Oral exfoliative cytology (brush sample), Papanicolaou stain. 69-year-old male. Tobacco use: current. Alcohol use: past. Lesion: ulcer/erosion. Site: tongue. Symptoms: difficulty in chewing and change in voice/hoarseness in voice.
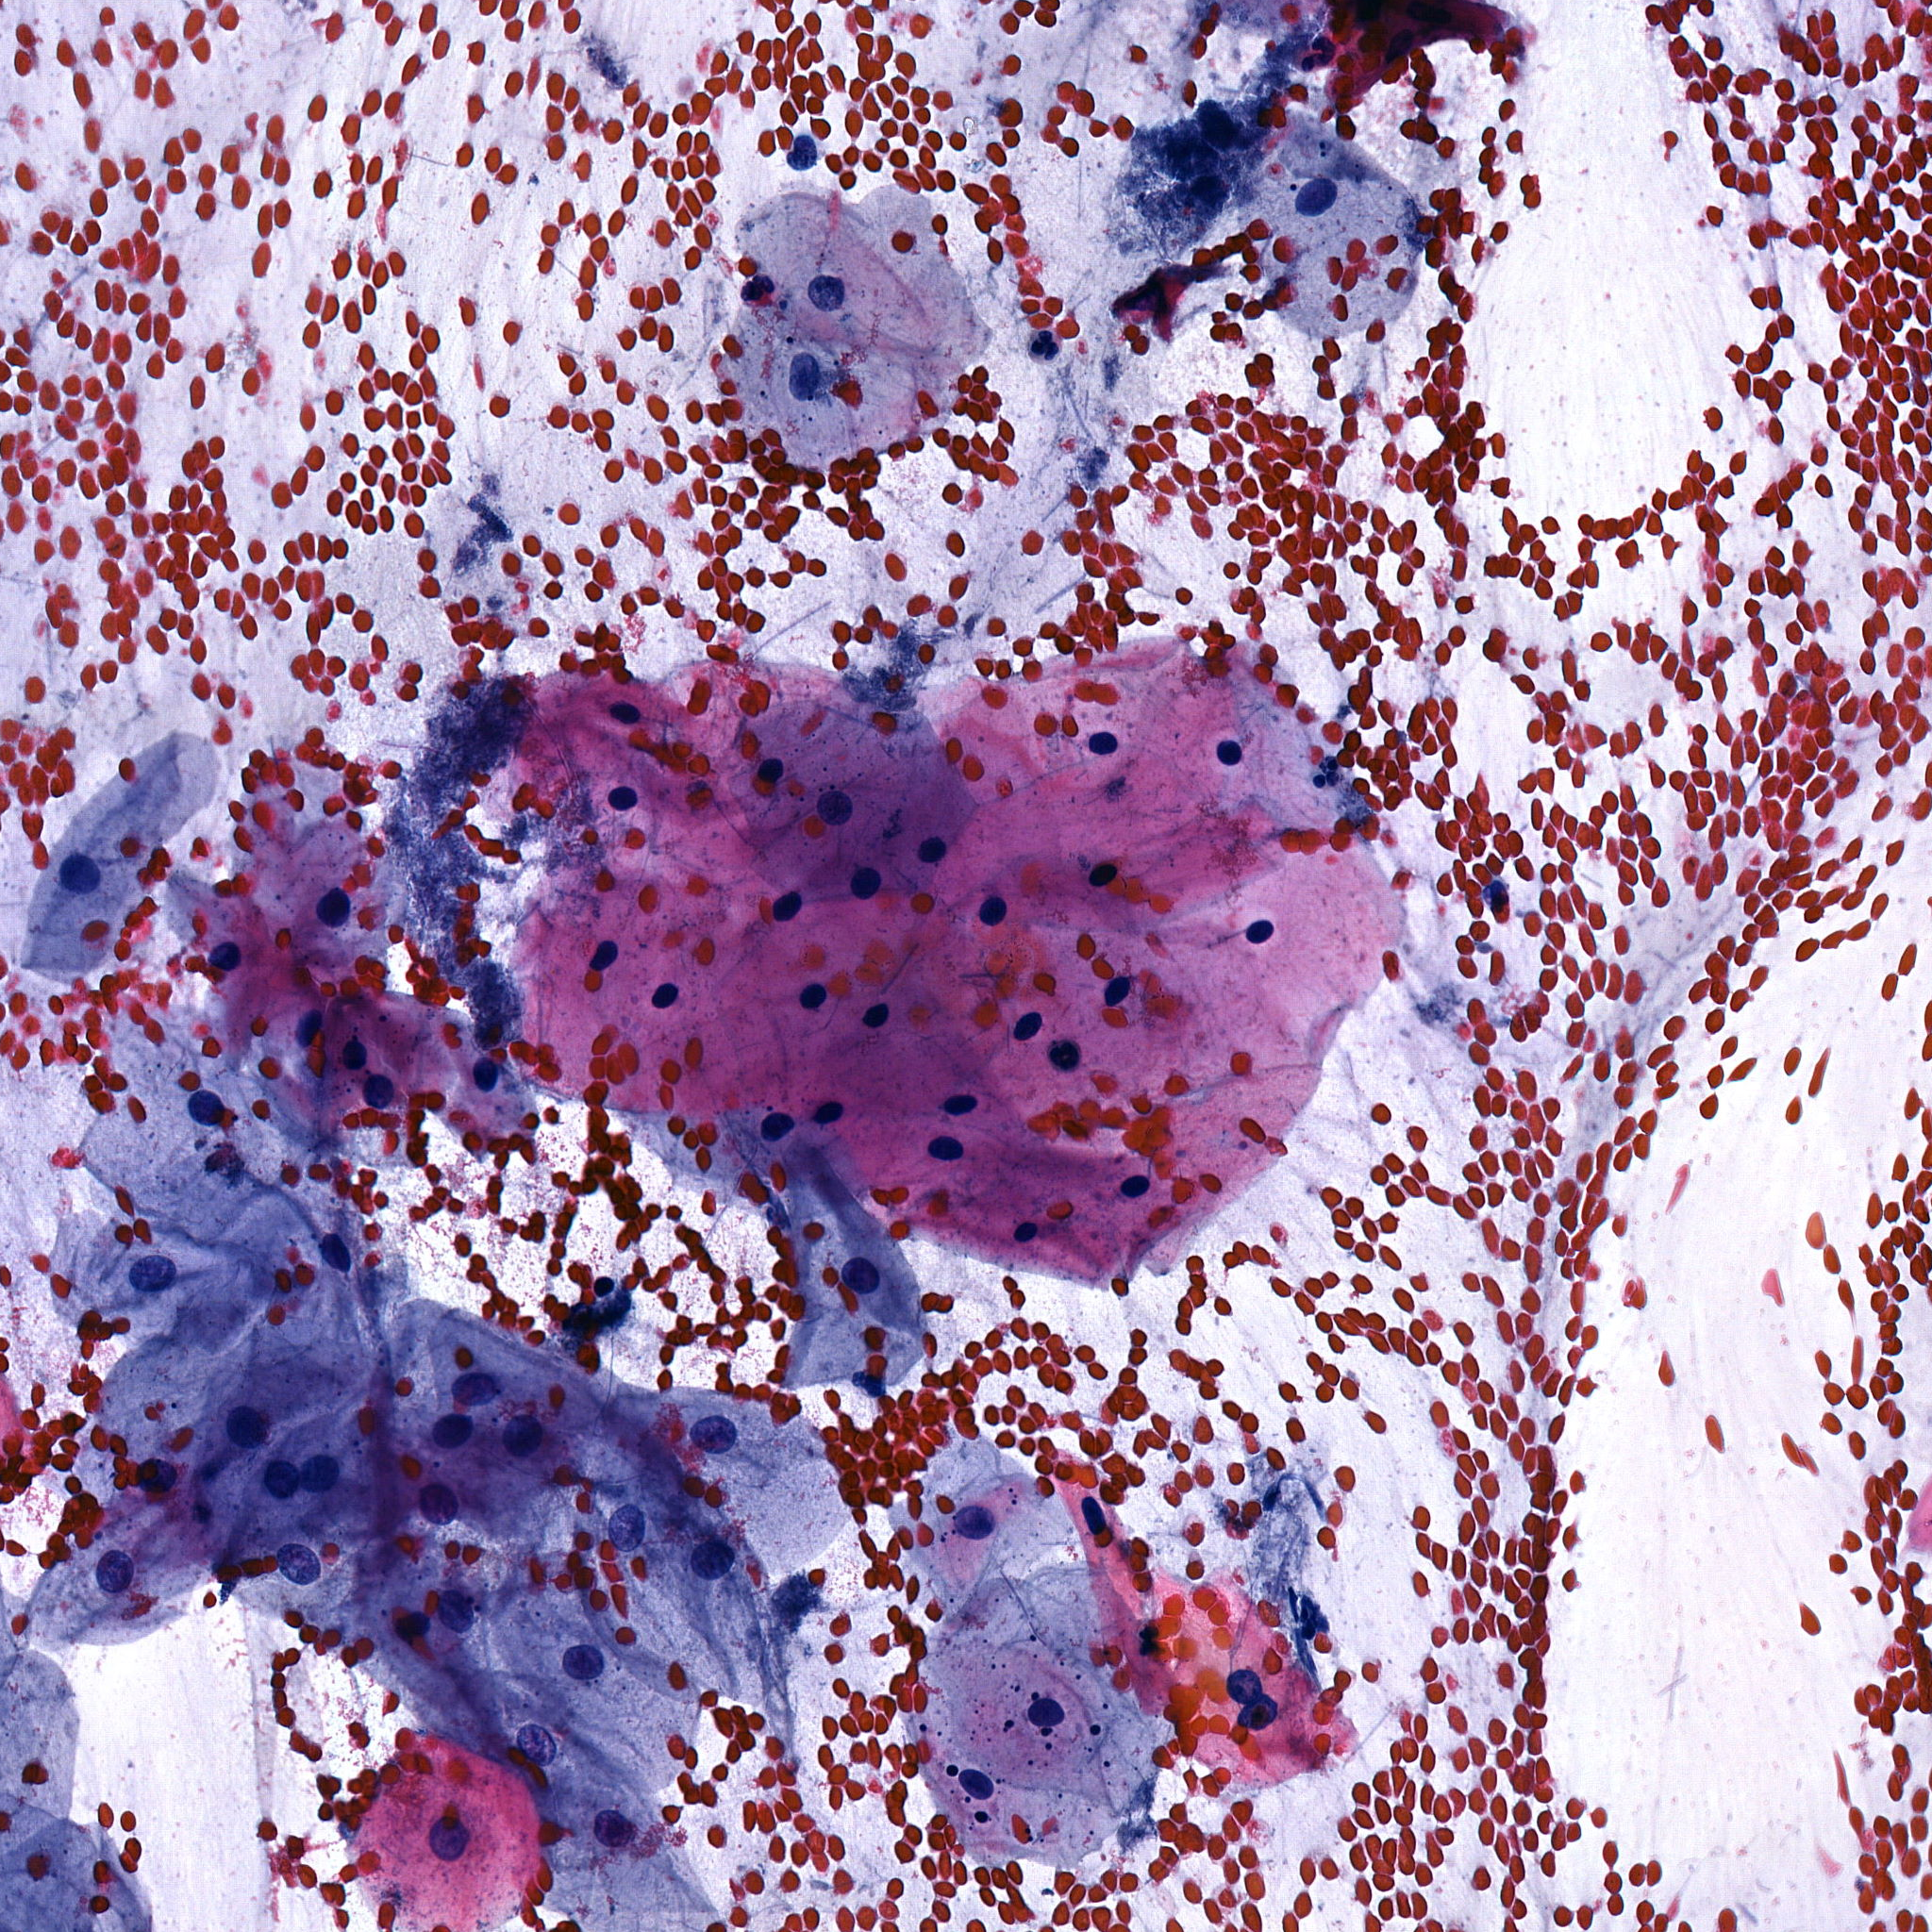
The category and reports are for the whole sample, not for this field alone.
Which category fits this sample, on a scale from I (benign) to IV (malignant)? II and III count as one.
Category II or III: mild changes up to atypical or suspicious cells, not definitely malignant.
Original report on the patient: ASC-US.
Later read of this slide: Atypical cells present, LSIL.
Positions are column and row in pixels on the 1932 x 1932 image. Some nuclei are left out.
Nuclei: column 1314, row 196; column 826, row 292; column 804, row 377; column 625, row 714; column 1102, row 743; column 1230, row 753; column 771, row 772; column 623, row 799; column 834, row 807; column 932, row 849; column 81, row 874; column 1104, row 875; column 866, row 883; column 787, row 906; column 333, row 908; column 992, row 912; column 1259, row 931; column 225, row 955; column 603, row 956; column 1116, row 991; column 665, row 995; column 814, row 997; column 876, row 1016; column 1027, row 1026; column 310, row 1027; column 1064, row 1055; column 355, row 1056; column 485, row 1075; column 380, row 1093; column 960, row 1105; column 207, row 1108; column 829, row 1112; column 777, row 1126; column 945, row 1148; column 1135, row 1187; column 1026, row 1232; column 337, row 1253; column 152, row 1273; column 860, row 1275; column 475, row 1390; column 247, row 1426; column 452, row 1430; column 714, row 1434; column 523, row 1435; column 320, row 1473; column 282, row 1479; column 440, row 1504; column 1093, row 1516; column 975, row 1522; column 626, row 1527; column 712, row 1559; column 298, row 1564; column 114, row 1571; column 456, row 1611; column 583, row 1662; column 1244, row 1687; column 1046, row 1713; column 976, row 1784; column 614, row 1828; column 449, row 1840